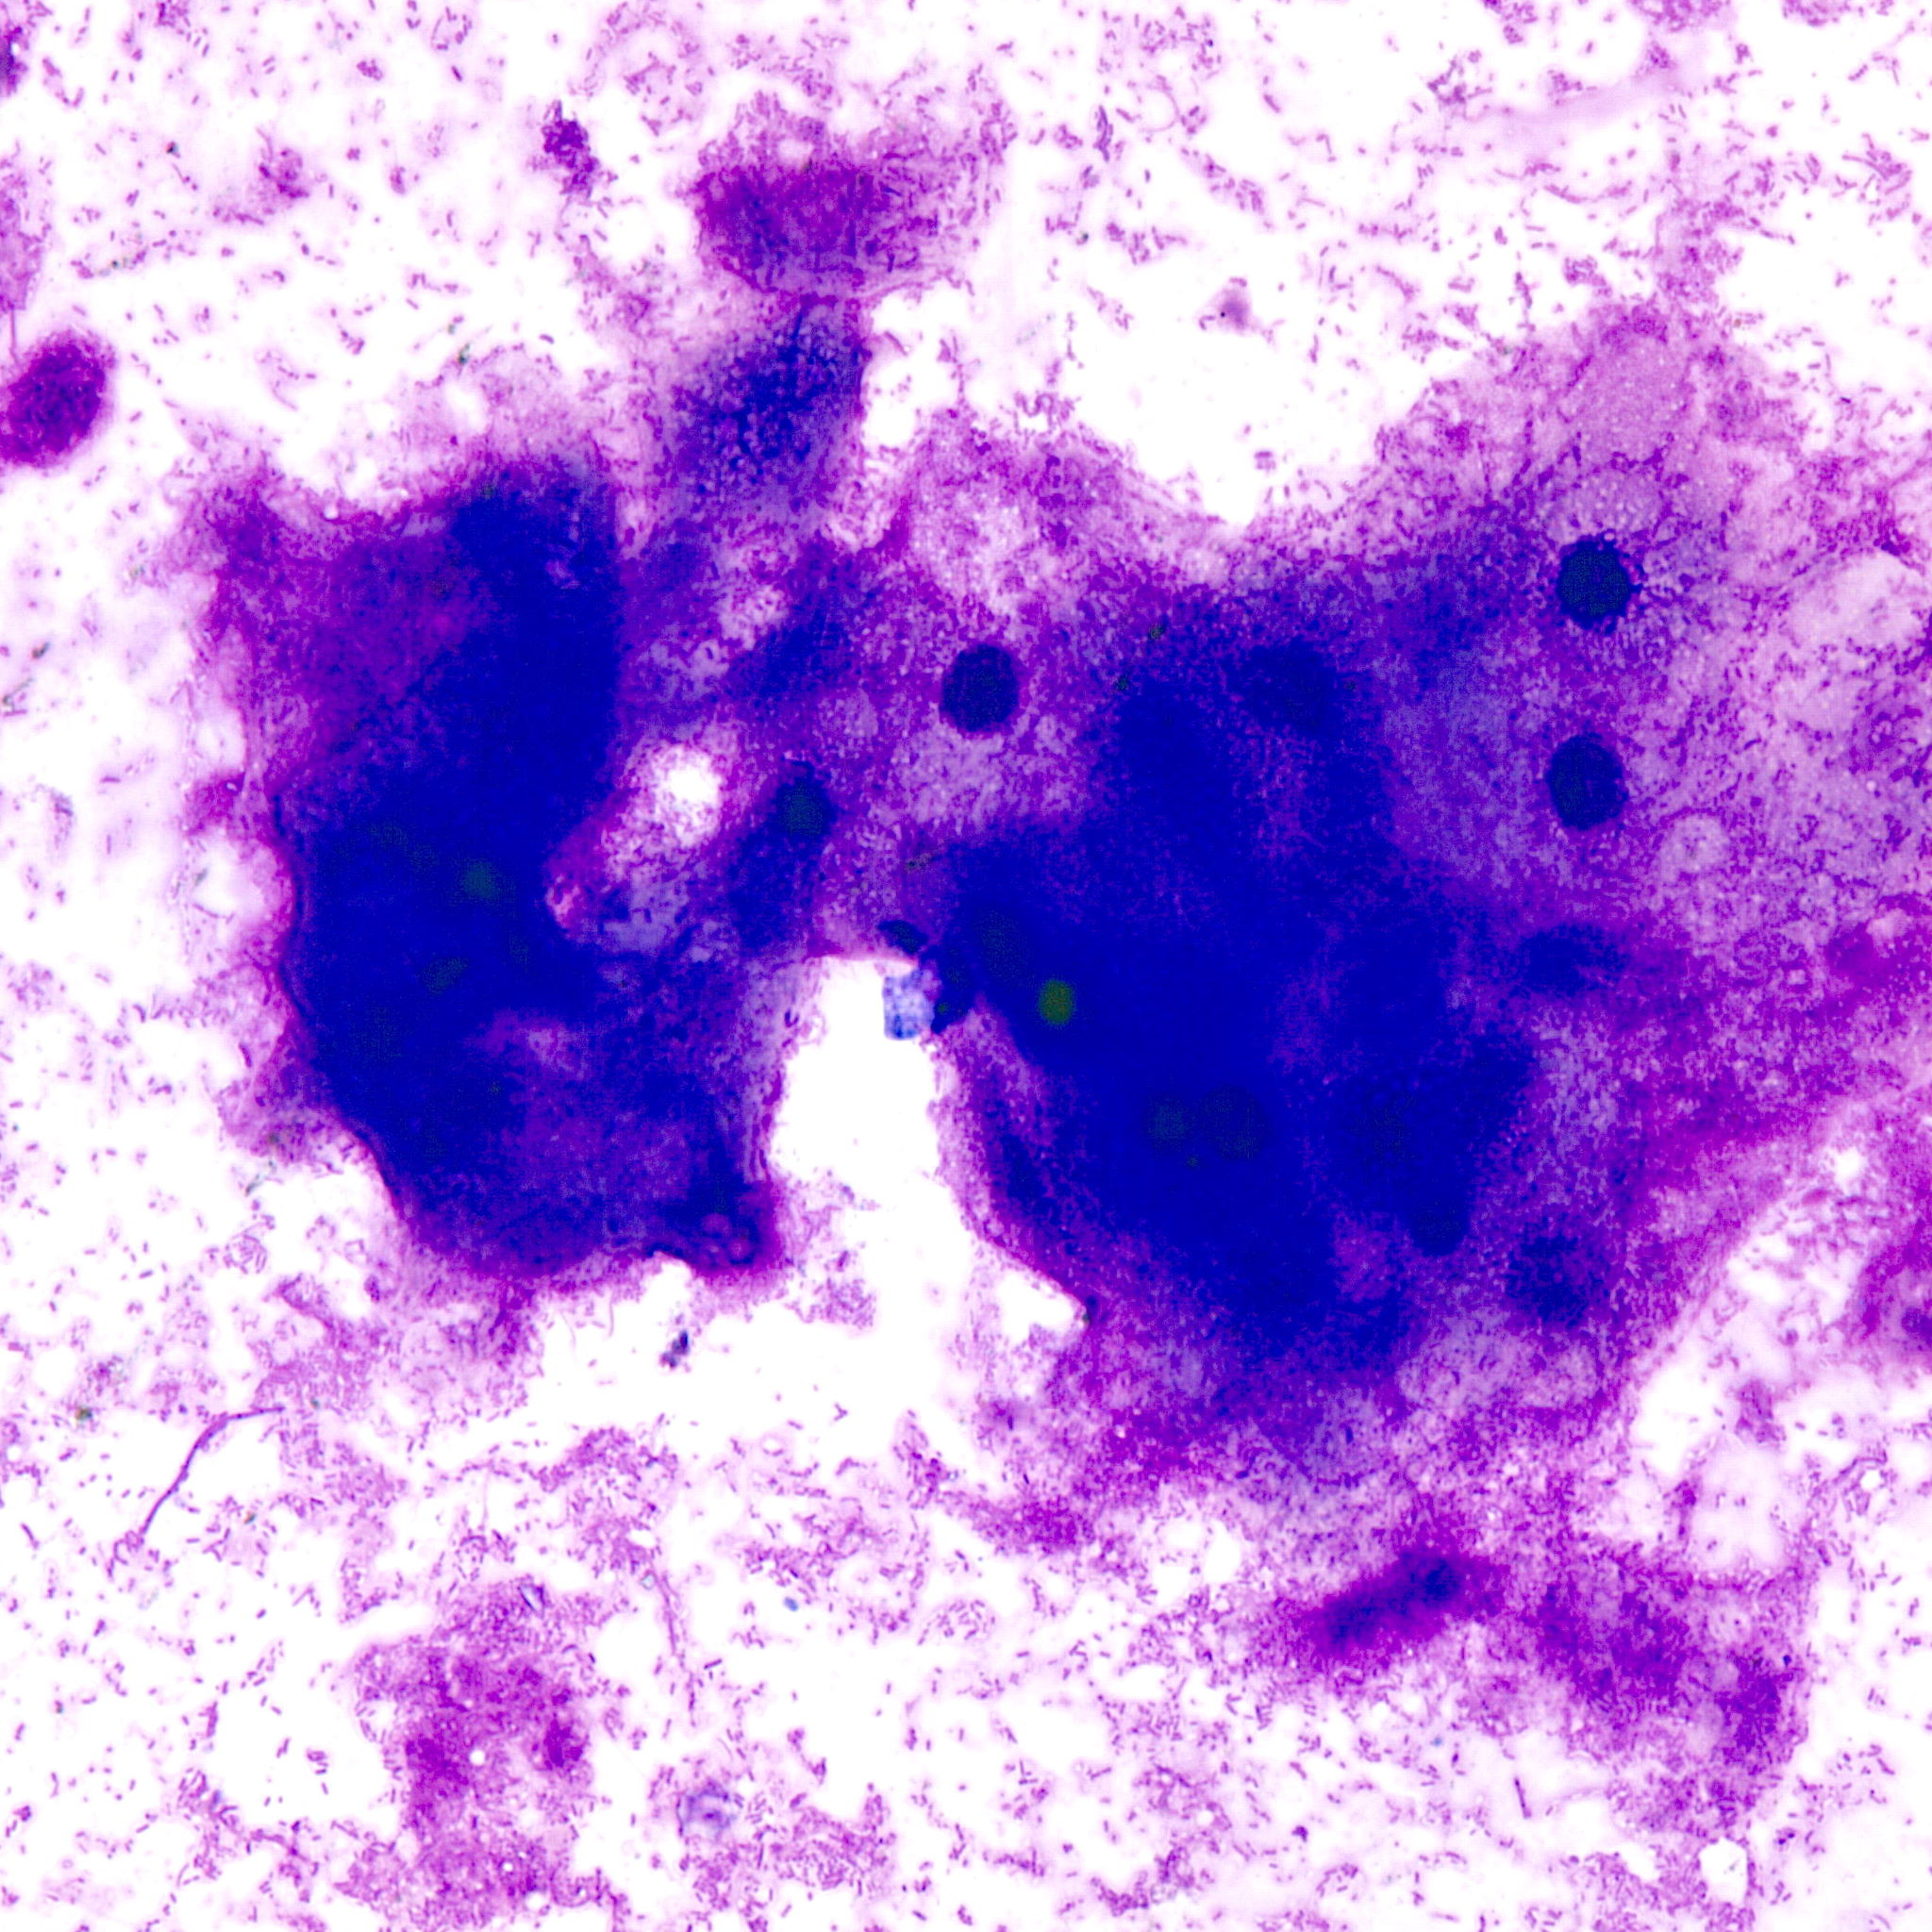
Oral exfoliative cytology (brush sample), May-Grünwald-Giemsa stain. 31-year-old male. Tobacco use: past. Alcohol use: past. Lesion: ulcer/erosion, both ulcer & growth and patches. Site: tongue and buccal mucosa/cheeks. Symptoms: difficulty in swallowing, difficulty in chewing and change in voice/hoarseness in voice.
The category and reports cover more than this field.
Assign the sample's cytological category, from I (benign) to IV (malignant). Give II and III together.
Category II or III: mild changes up to atypical or suspicious cells, not definitely malignant.
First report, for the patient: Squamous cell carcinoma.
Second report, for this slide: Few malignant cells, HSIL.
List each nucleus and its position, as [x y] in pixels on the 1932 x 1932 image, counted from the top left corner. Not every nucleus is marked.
Nuclei: [1595 586]; [7 653]; [980 689]; [1586 783]